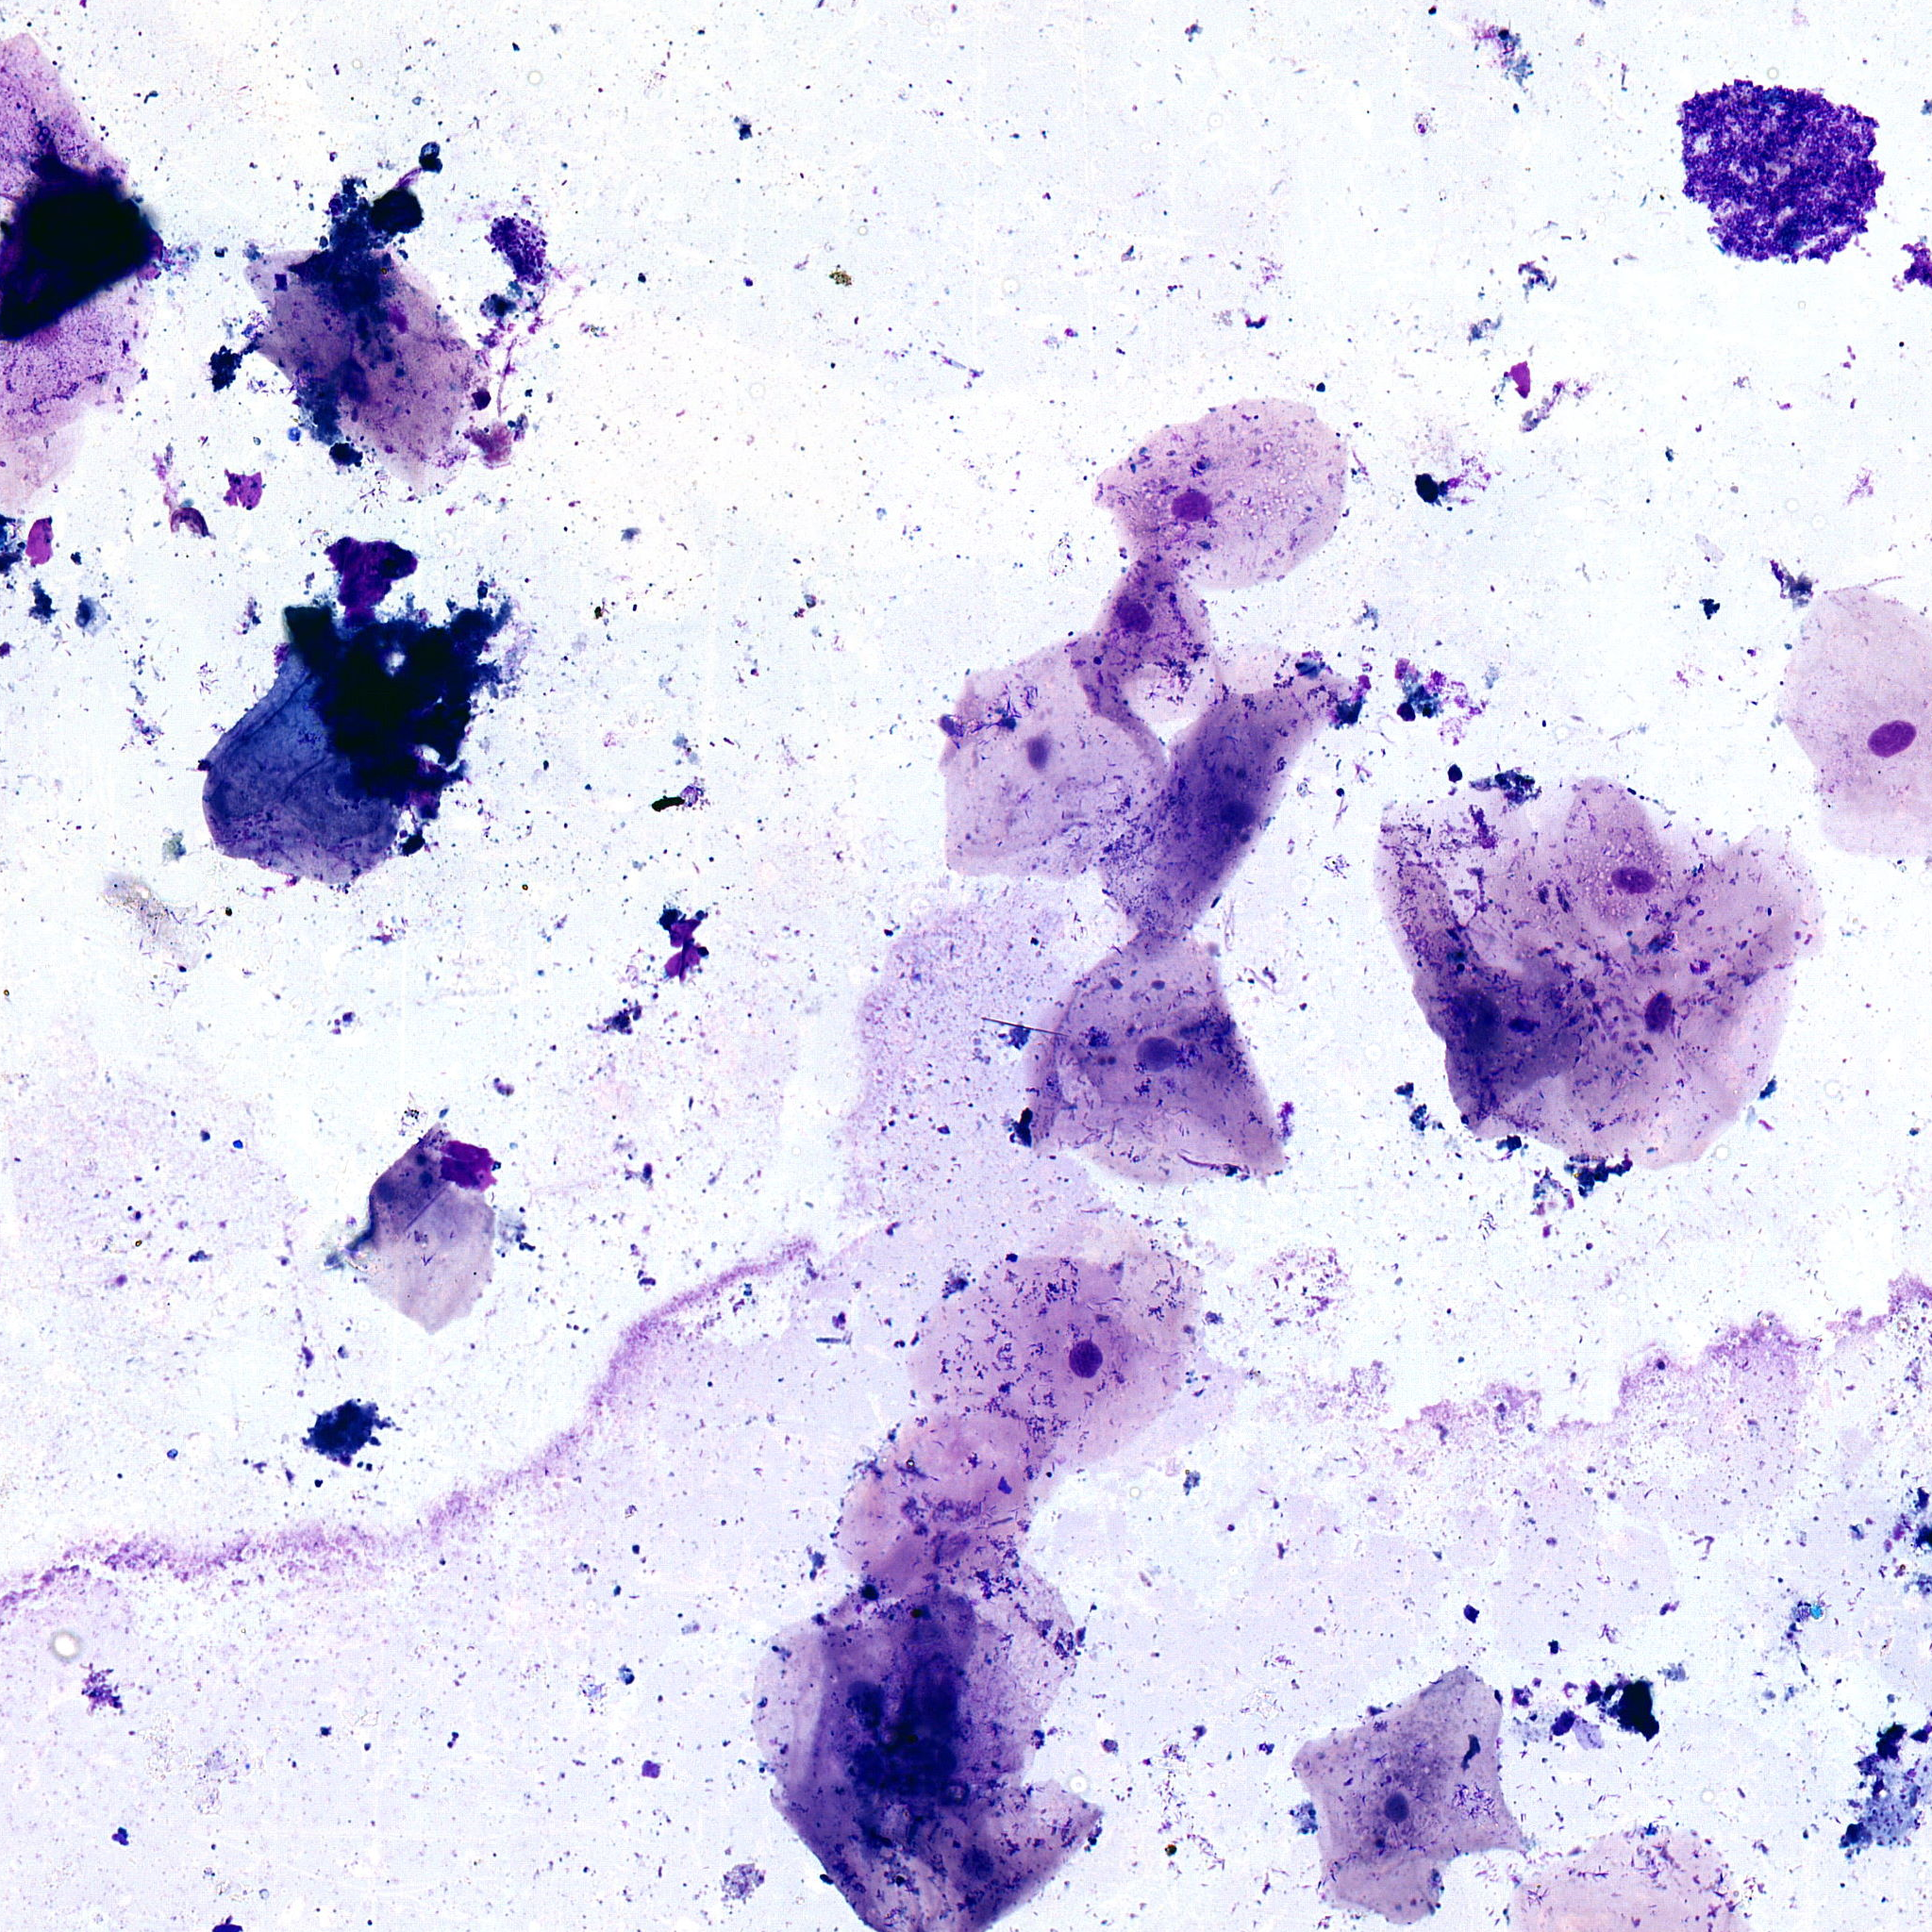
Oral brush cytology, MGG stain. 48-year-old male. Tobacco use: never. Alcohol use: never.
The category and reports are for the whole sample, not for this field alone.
Sample category I (scale I to IV): normal or benign squamous epithelial cells, no cytological atypia.
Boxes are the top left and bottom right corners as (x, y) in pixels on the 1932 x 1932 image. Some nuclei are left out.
Nuclei: (28, 320), (60, 350); (342, 360), (370, 402); (1172, 490), (1213, 523); (1116, 597), (1151, 634); (1867, 721), (1917, 758); (1026, 736), (1051, 774); (1222, 802), (1256, 826); (1611, 868), (1656, 892); (1646, 991), (1672, 1035); (1137, 1038), (1180, 1073); (1069, 1341), (1103, 1379); (1383, 1790), (1409, 1824); (963, 1847), (993, 1879)
Original report on the patient: Normal.
Later read of this slide: NILM.